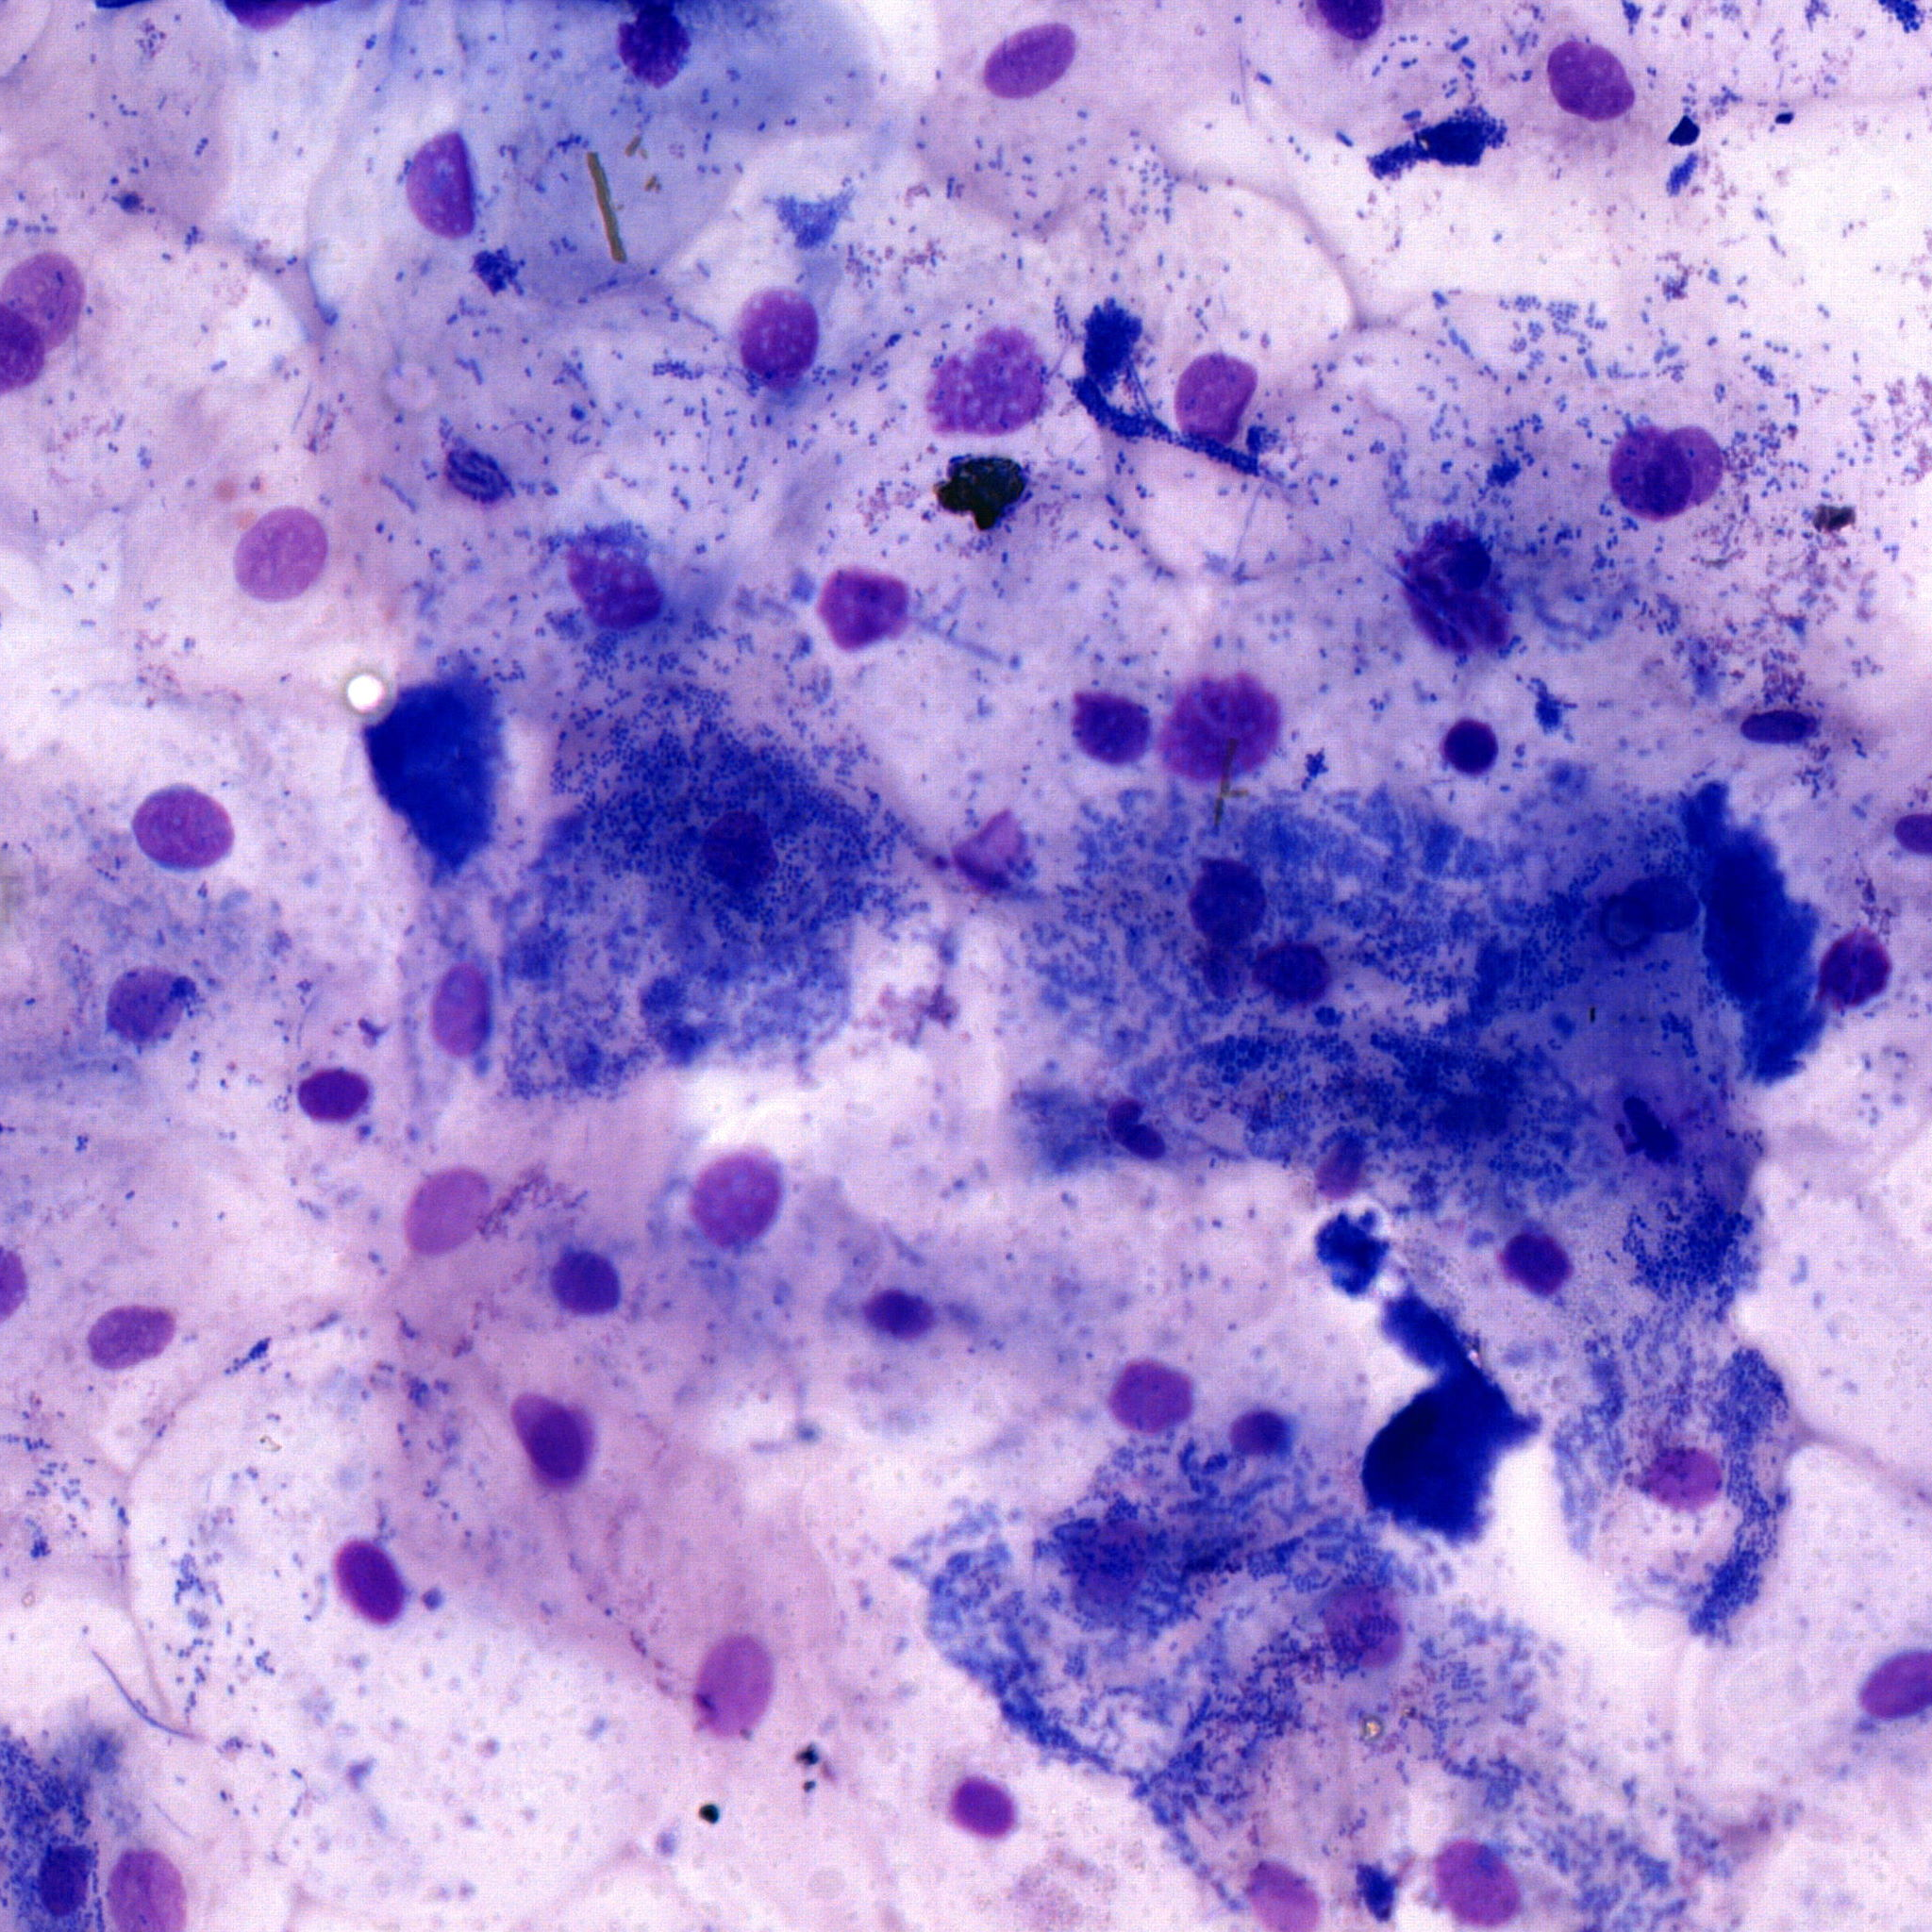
Oral exfoliative cytology (brush sample), MGG stain.
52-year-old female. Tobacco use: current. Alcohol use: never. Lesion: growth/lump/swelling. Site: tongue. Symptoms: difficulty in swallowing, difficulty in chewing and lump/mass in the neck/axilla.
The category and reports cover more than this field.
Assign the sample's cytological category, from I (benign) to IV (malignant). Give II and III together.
Category I: normal or benign squamous epithelial cells, no cytological atypia.
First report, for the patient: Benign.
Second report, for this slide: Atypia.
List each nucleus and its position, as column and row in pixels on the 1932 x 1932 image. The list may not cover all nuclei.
Nuclei: column 262, row 14; column 1351, row 21; column 655, row 49; column 1030, row 60; column 1591, row 79; column 438, row 184; column 42, row 300; column 777, row 338; column 21, row 349; column 1216, row 400; column 1698, row 467; column 1650, row 472; column 281, row 554; column 615, row 584; column 1777, row 727; column 1219, row 728; column 1113, row 730; column 1471, row 747; column 183, row 828; column 1915, row 834; column 741, row 847; column 1227, row 902; column 1658, row 906; column 1857, row 969; column 1289, row 974; column 145, row 1005; column 461, row 1010; column 335, row 1095; column 1125, row 1120; column 1145, row 1141; column 1338, row 1171; column 736, row 1199; column 448, row 1211; column 1533, row 1265; column 585, row 1280; column 18, row 1282; column 899, row 1314; column 130, row 1338; column 1150, row 1396; column 1259, row 1434; column 552, row 1441; column 1680, row 1479; column 370, row 1582; column 1895, row 1685; column 734, row 1685; column 982, row 1807; column 65, row 1882; column 1477, row 1883; column 146, row 1890; column 1282, row 1896